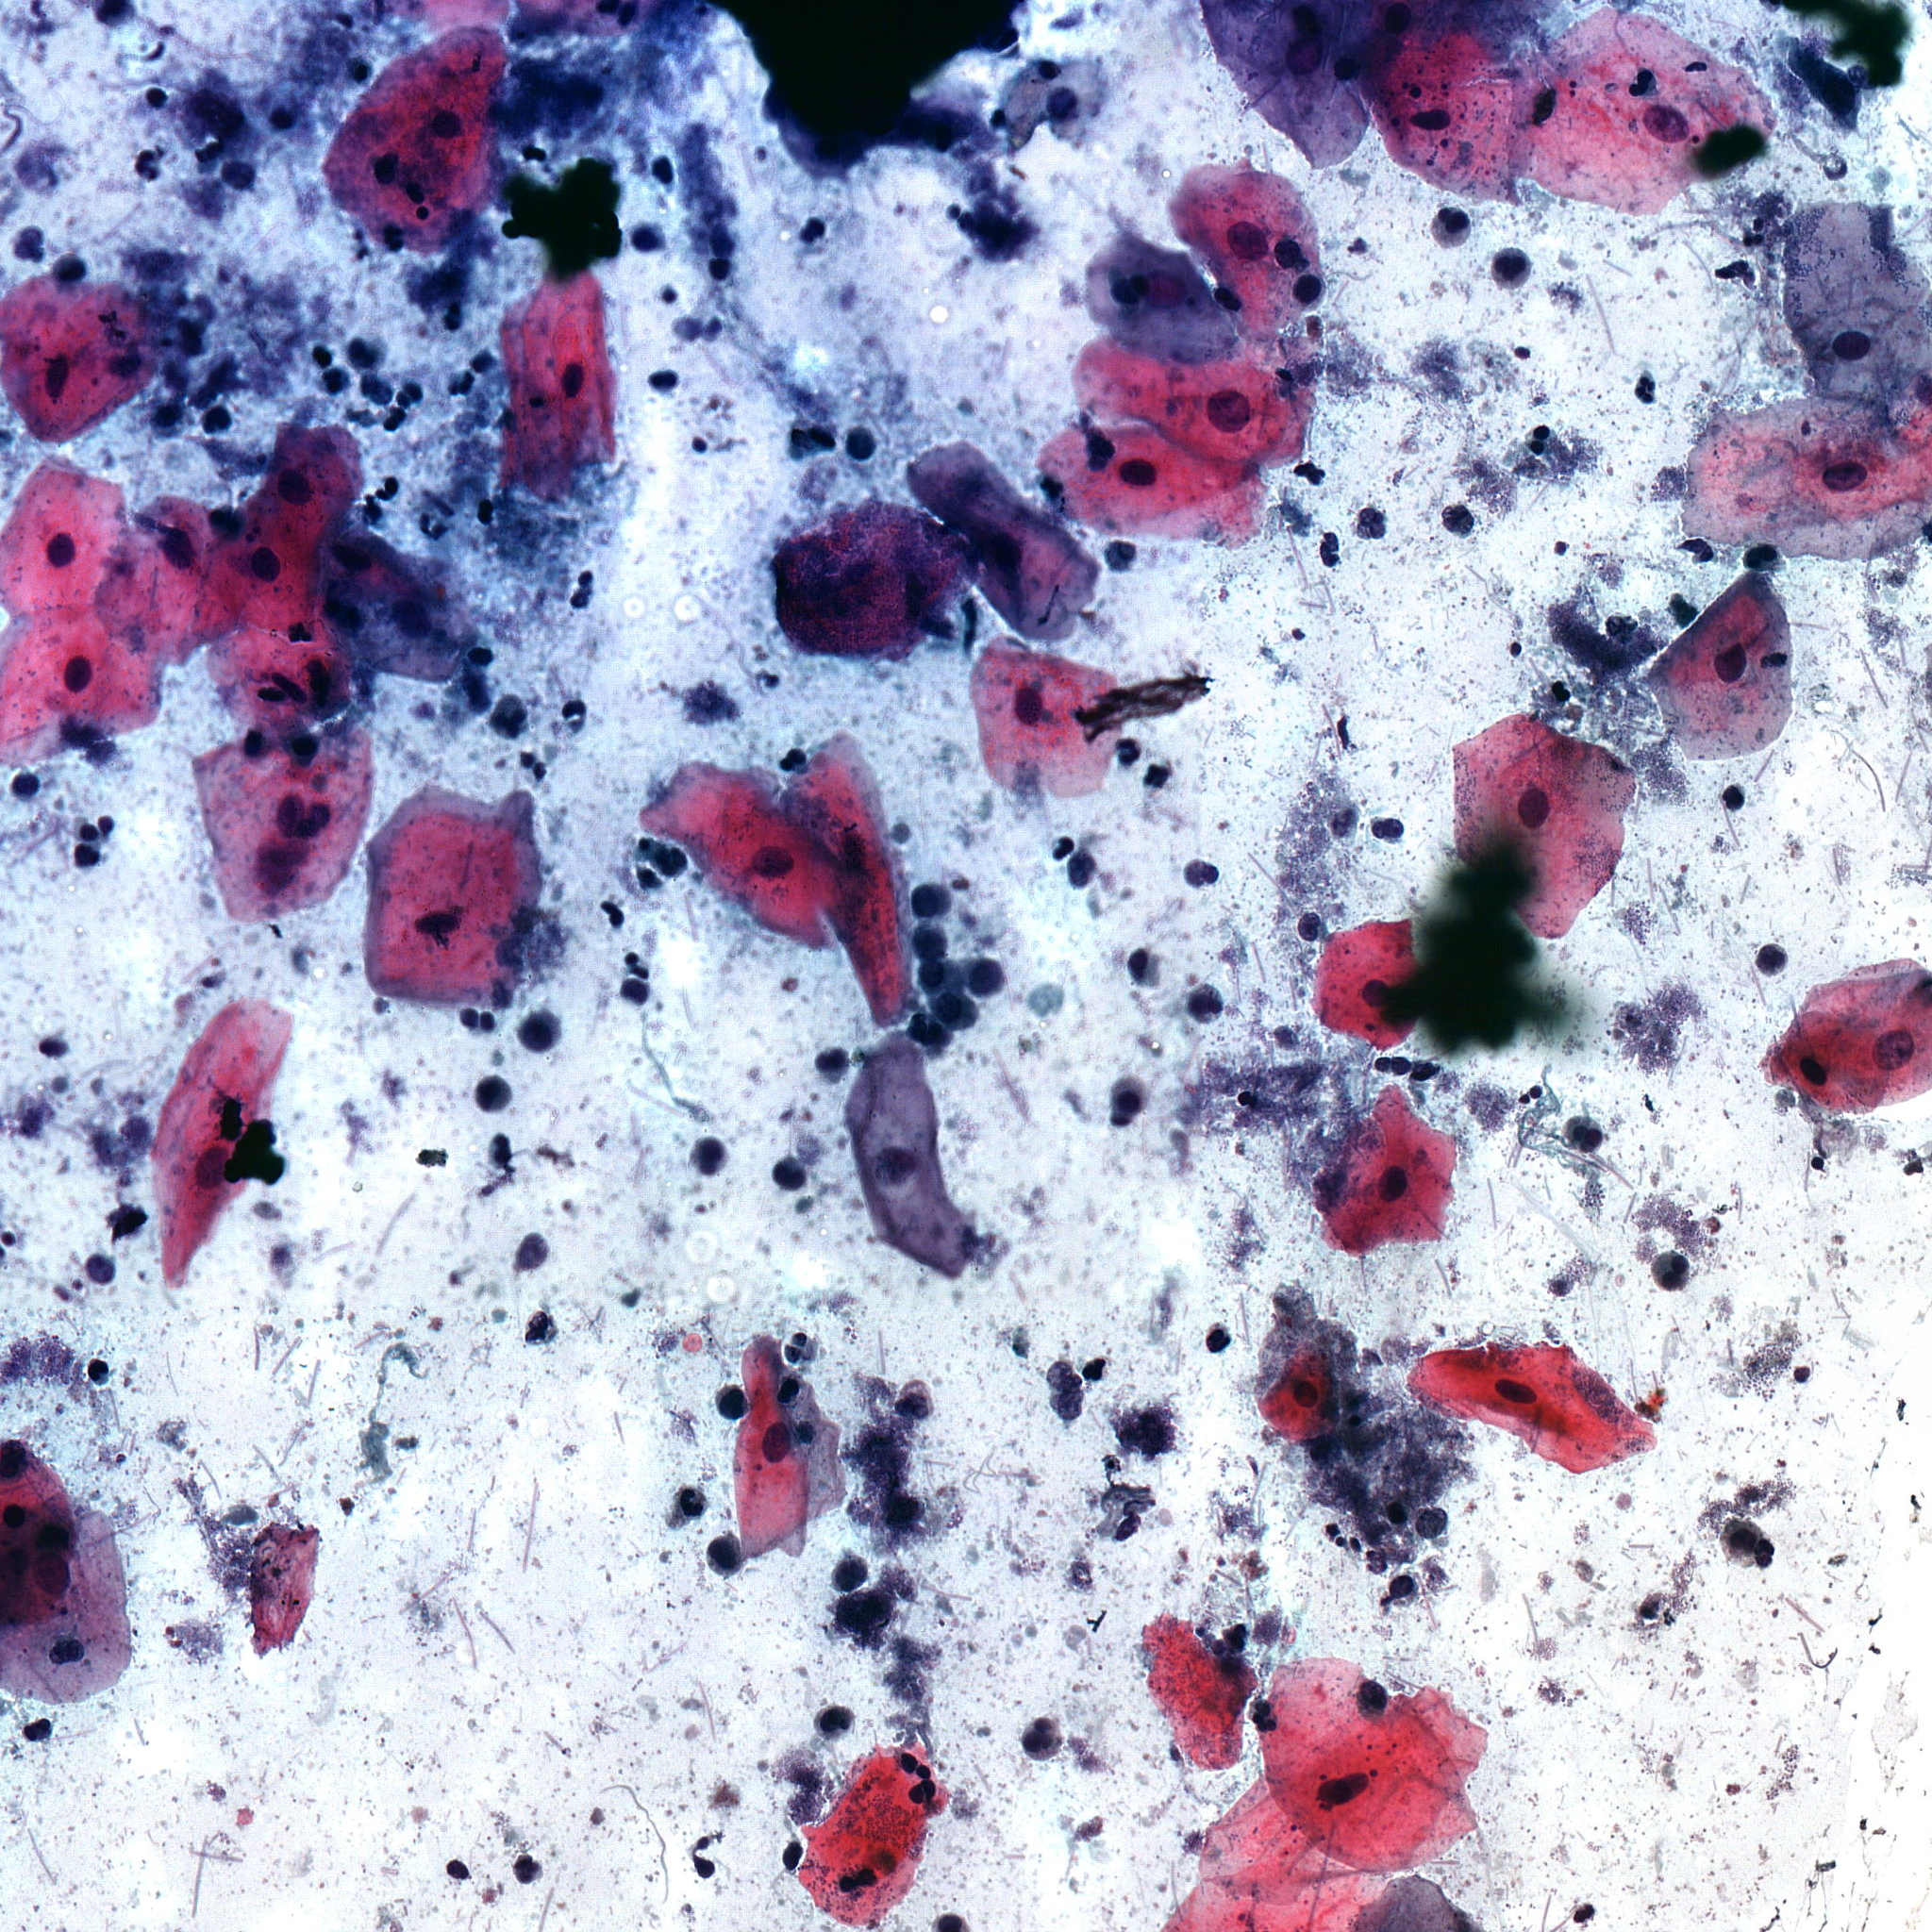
Cells brushed from the oral mucosa, Pap stain.
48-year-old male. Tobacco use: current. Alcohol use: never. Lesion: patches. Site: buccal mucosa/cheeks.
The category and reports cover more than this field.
The sample was graded category I on a scale from I to IV: normal or benign squamous epithelial cells, no cytological atypia.
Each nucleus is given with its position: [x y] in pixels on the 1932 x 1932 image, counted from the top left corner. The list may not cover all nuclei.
Nuclei: [1305 56]; [1430 120]; [1666 124]; [446 125]; [386 169]; [1248 242]; [1853 346]; [58 376]; [574 381]; [1229 411]; [1137 472]; [1845 476]; [294 487]; [180 549]; [61 550]; [1008 550]; [266 564]; [1730 662]; [77 674]; [1030 707]; [1534 809]; [291 816]; [773 861]; [437 923]; [1375 992]; [1894 1049]; [1812 1071]; [899 1164]; [211 1167]; [1393 1183]; [1516 1391]; [1306 1394]; [777 1442]; [51 1575]; [1343 1787]
First report, for the patient: Normal.
Second report, for this slide: NILM.